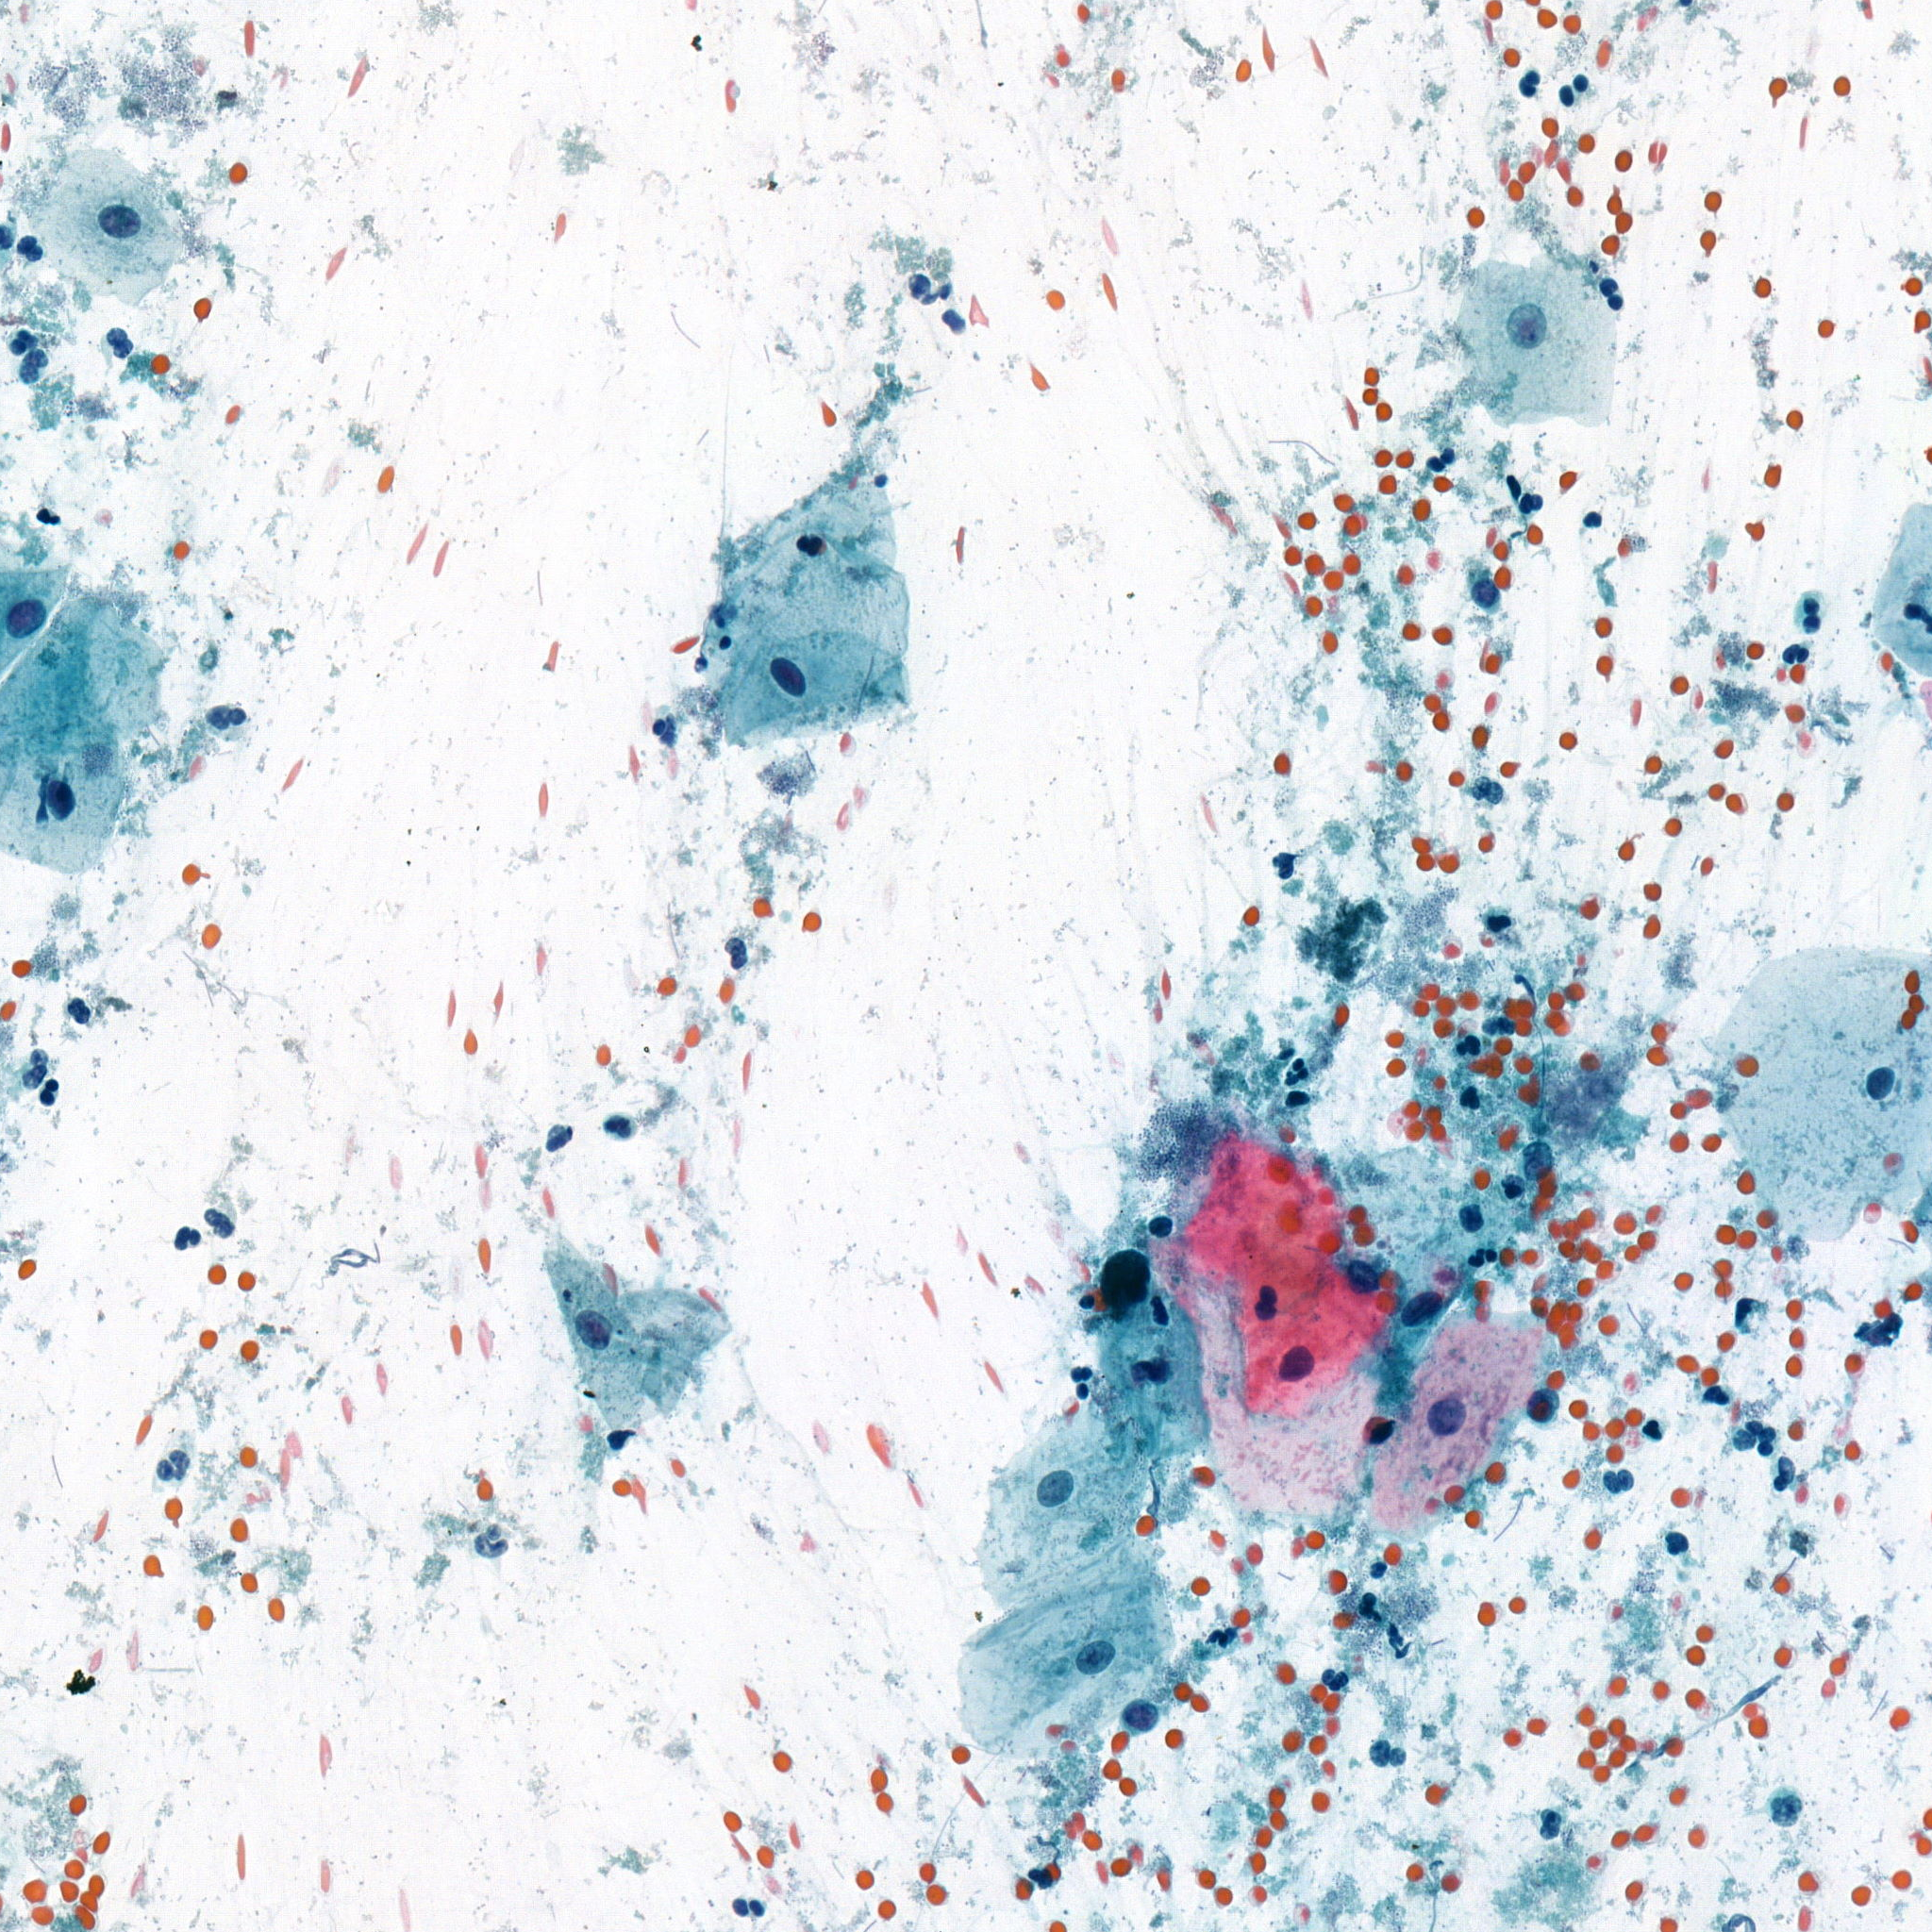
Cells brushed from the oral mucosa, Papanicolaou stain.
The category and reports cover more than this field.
Sample category II or III (scale I to IV): mild changes up to atypical or suspicious cells, not definitely malignant.
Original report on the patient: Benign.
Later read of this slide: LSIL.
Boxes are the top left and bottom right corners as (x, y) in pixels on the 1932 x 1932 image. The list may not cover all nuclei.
Nuclei: (97, 204), (140, 237); (1507, 305), (1547, 347); (1904, 604), (1926, 619); (7, 599), (46, 638); (769, 657), (806, 695); (43, 780), (74, 819); (1865, 1067), (1894, 1099); (1459, 1205), (1483, 1232); (1345, 1257), (1379, 1292); (1257, 1285), (1275, 1304); (1400, 1291), (1443, 1326); (1150, 1295), (1168, 1325); (1255, 1302), (1275, 1320); (576, 1311), (610, 1349); (1277, 1345), (1313, 1380); (1130, 1357), (1169, 1383); (1425, 1397), (1465, 1436); (1036, 1470), (1073, 1507); (1074, 1641), (1114, 1674)